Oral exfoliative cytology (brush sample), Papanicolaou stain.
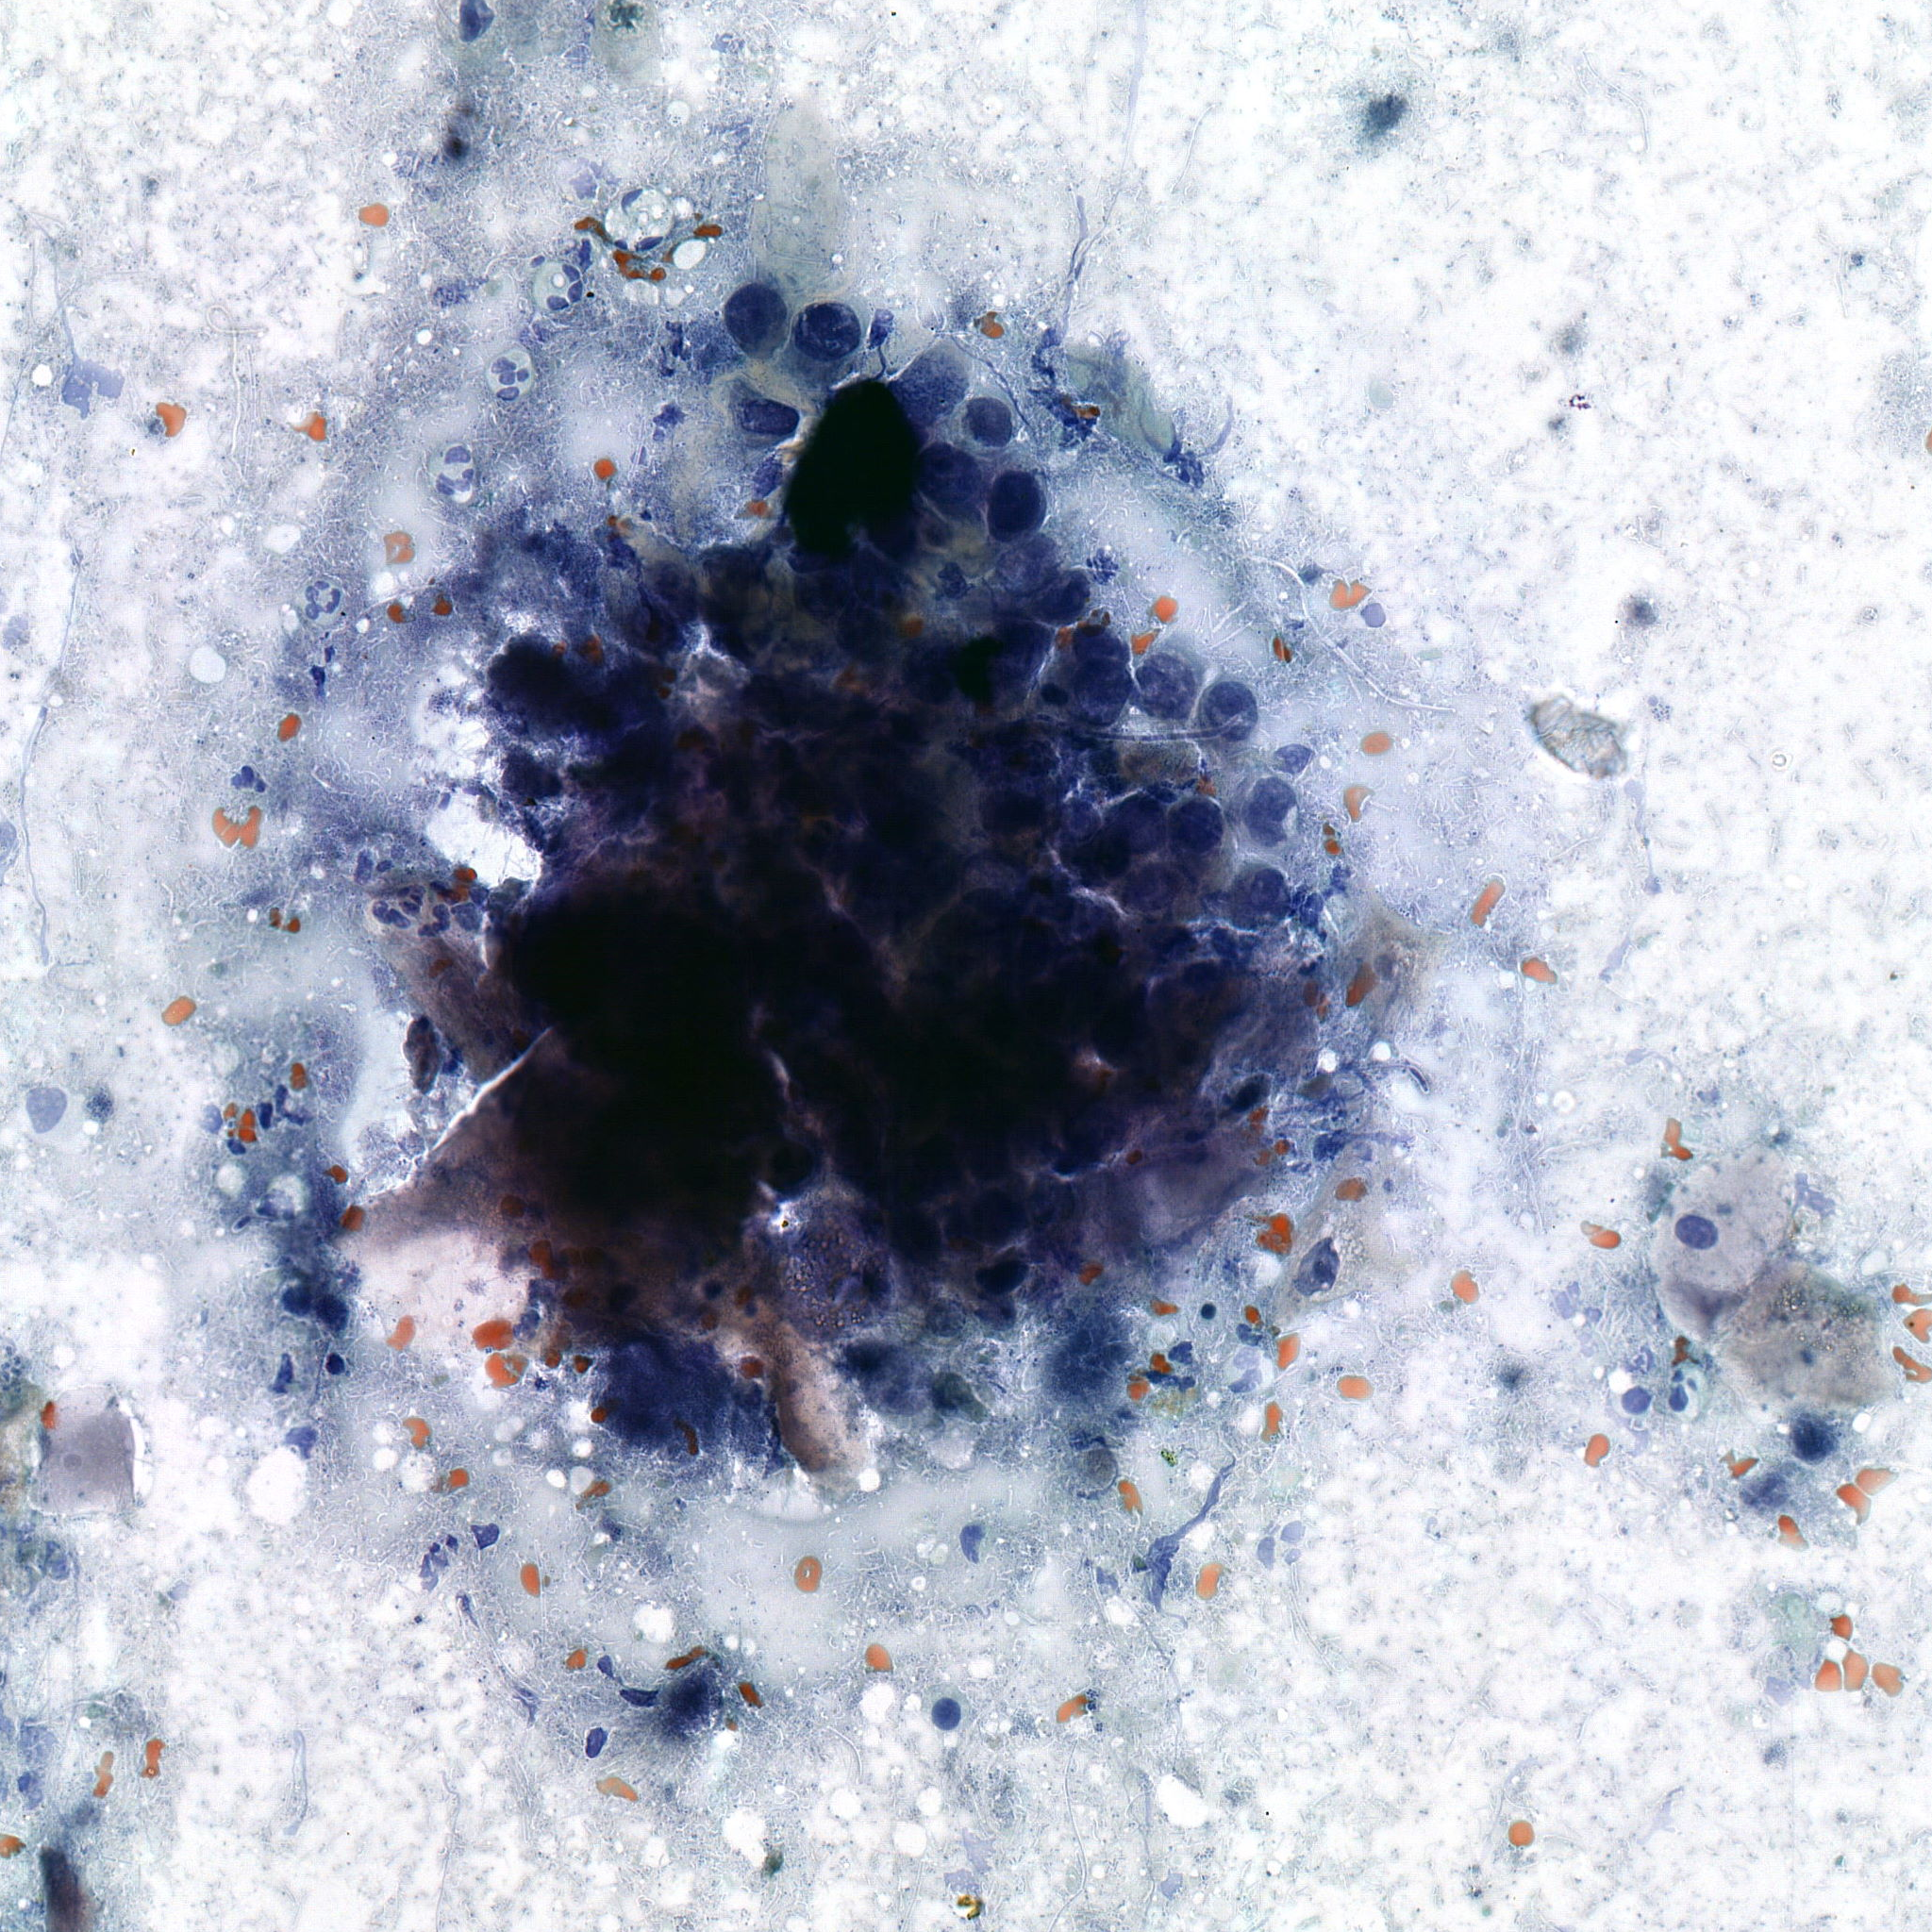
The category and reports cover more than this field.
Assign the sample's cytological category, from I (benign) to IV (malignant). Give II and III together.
Category II or III: mild changes up to atypical or suspicious cells, not definitely malignant.
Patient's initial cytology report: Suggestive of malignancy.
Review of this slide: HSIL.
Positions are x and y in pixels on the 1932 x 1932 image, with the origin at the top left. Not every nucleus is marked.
Nuclei: x=756, y=325; x=828, y=331; x=930, y=388; x=947, y=483; x=1018, y=506; x=1026, y=566; x=1059, y=598; x=1101, y=644; x=1167, y=687; x=1101, y=693; x=1232, y=710; x=1015, y=811; x=1141, y=824; x=1195, y=825; x=1151, y=890; x=1052, y=1200; x=995, y=1216; x=1696, y=1232; x=916, y=1236; x=1002, y=1277